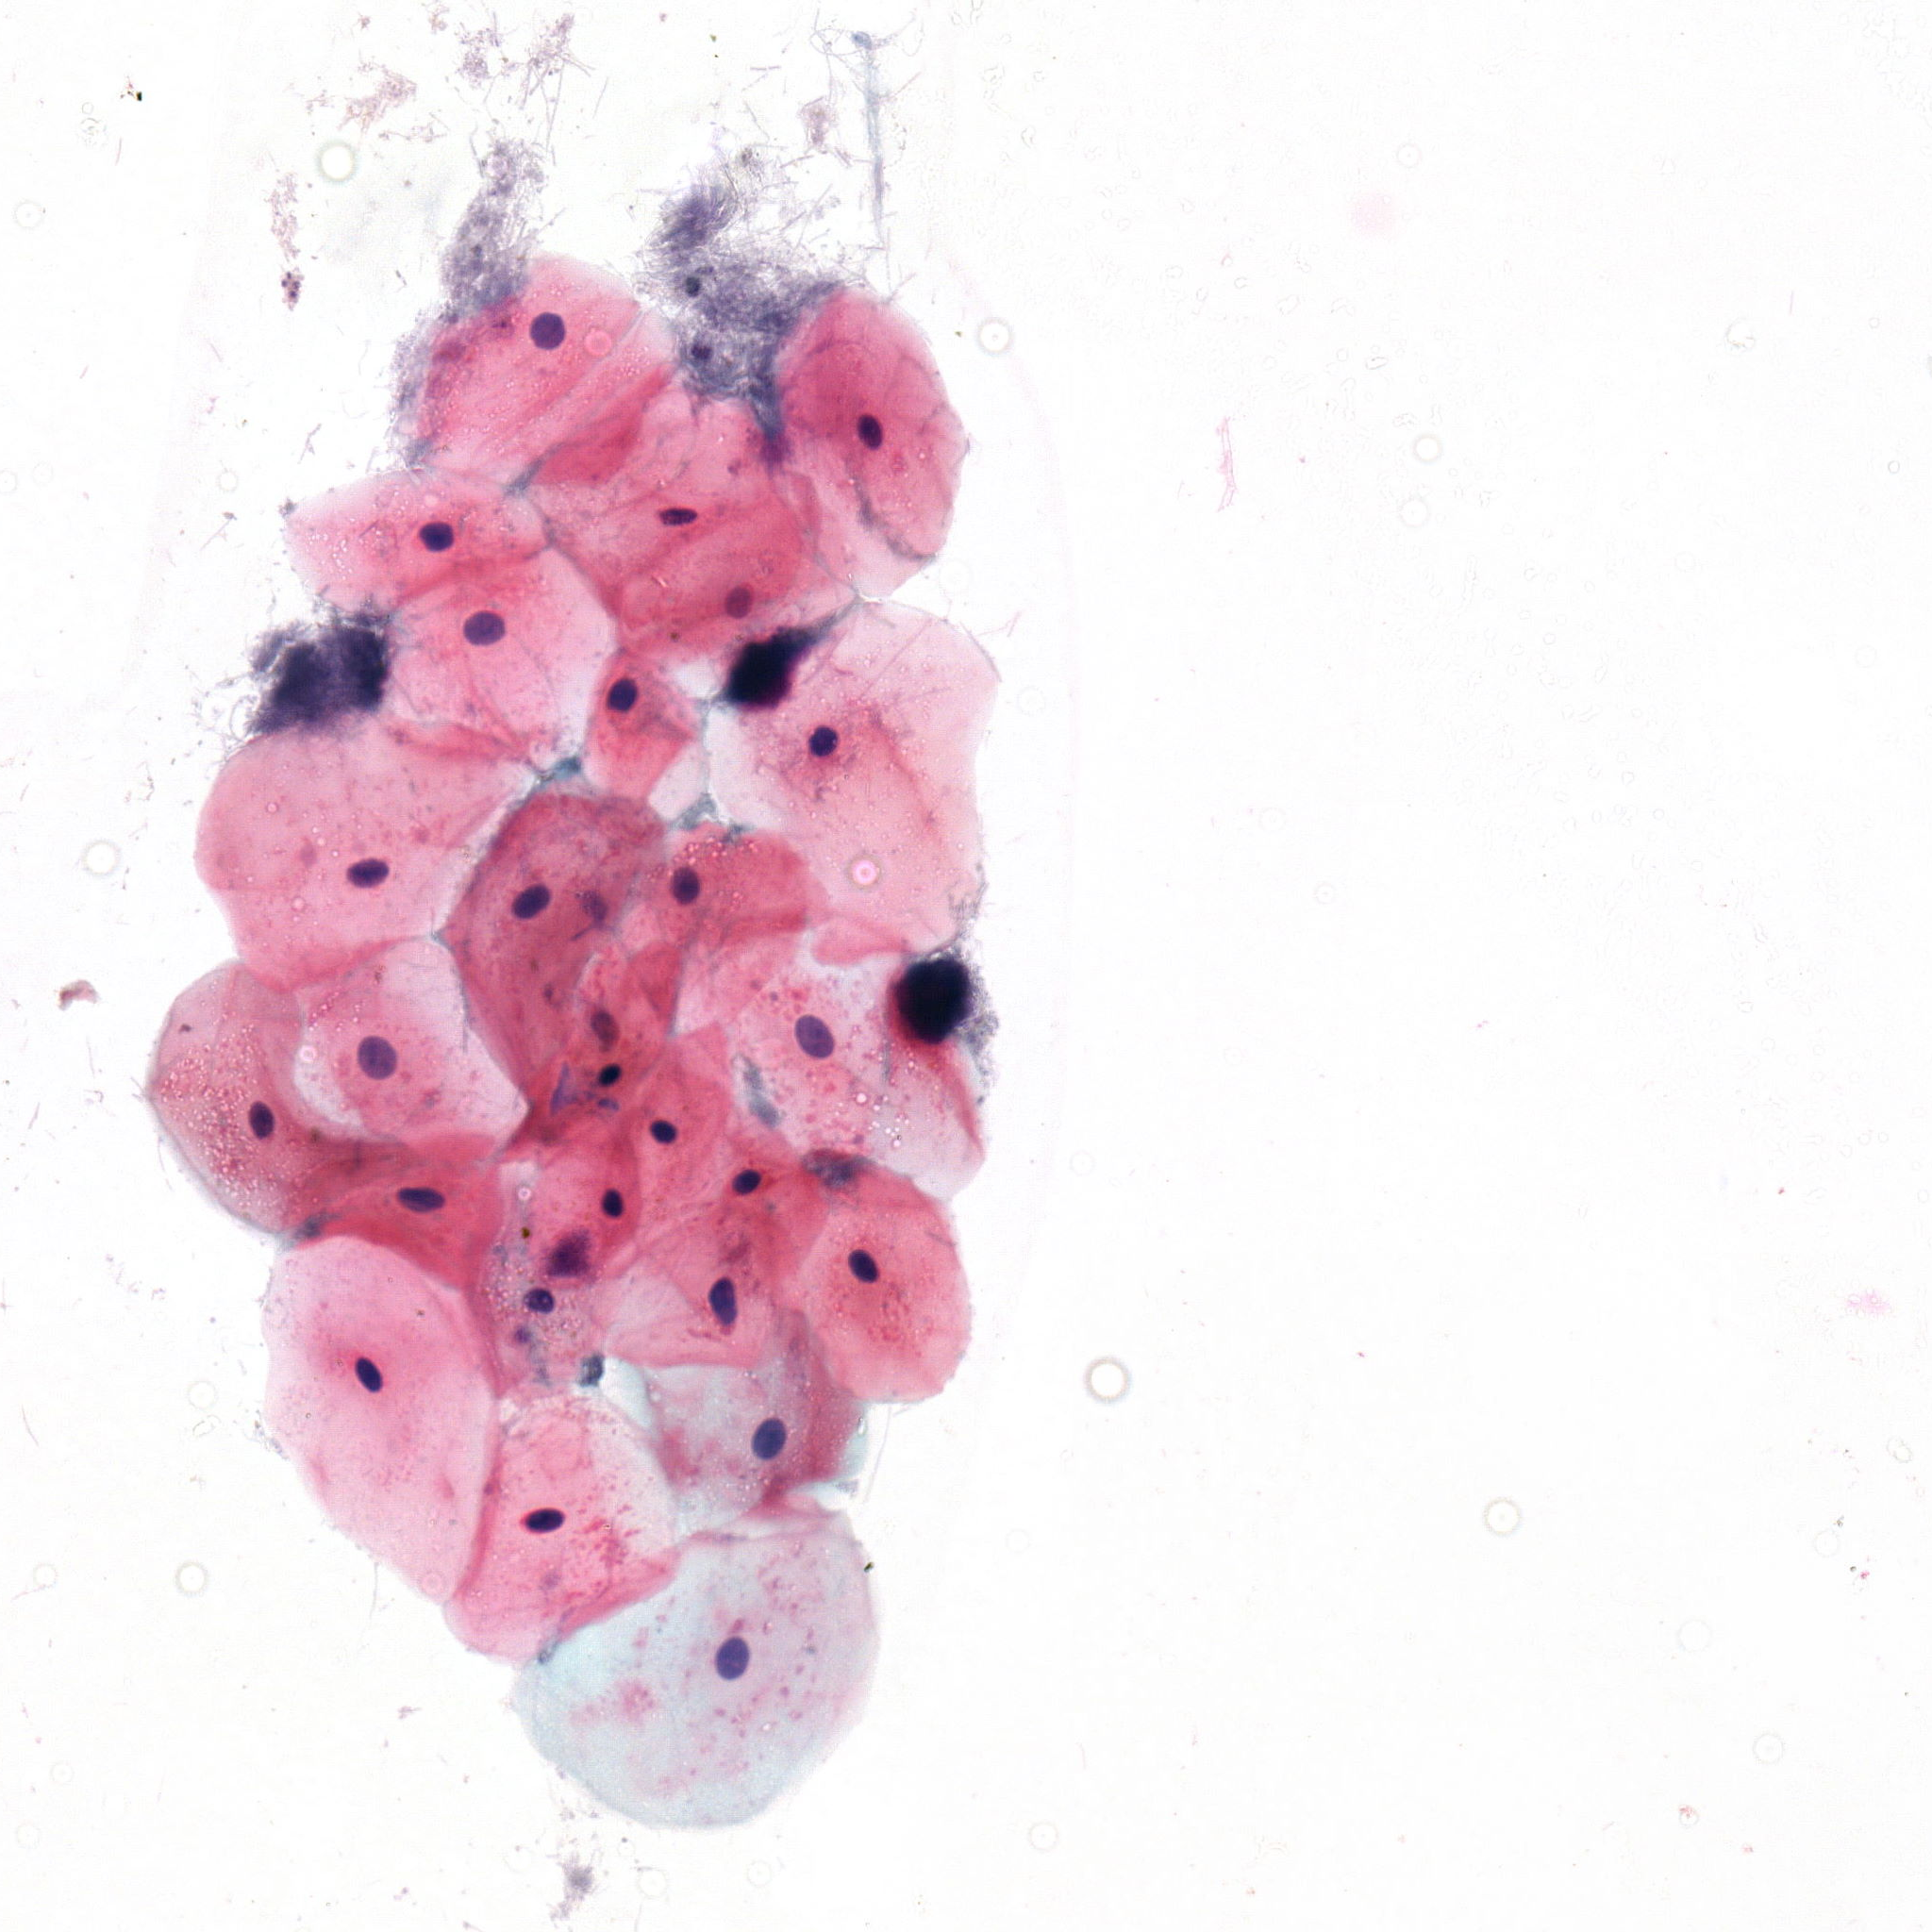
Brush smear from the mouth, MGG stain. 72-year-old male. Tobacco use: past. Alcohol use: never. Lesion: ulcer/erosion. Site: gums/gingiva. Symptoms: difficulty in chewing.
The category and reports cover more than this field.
The sample was graded category I on a scale from I to IV: benign squamous cells without atypia.
First report, for the patient: Normal.
Second report, for this slide: NILM.
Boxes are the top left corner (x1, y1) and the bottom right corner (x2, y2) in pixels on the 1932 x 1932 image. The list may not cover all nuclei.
Nuclei: x1=531, y1=312, x2=564, y2=349; x1=856, y1=413, x2=884, y2=453; x1=658, y1=505, x2=697, y2=525; x1=419, y1=521, x2=455, y2=555; x1=727, y1=583, x2=754, y2=618; x1=463, y1=609, x2=507, y2=647; x1=606, y1=678, x2=637, y2=711; x1=807, y1=726, x2=839, y2=758; x1=345, y1=858, x2=390, y2=891; x1=670, y1=867, x2=701, y2=906; x1=512, y1=883, x2=549, y2=920; x1=575, y1=890, x2=607, y2=921; x1=591, y1=1011, x2=618, y2=1052; x1=795, y1=1014, x2=834, y2=1059; x1=358, y1=1035, x2=396, y2=1079; x1=249, y1=1101, x2=274, y2=1140; x1=651, y1=1120, x2=677, y2=1143; x1=732, y1=1169, x2=760, y2=1195; x1=395, y1=1187, x2=443, y2=1213; x1=602, y1=1189, x2=624, y2=1217; x1=848, y1=1249, x2=878, y2=1281; x1=708, y1=1276, x2=736, y2=1324; x1=525, y1=1289, x2=554, y2=1312; x1=356, y1=1357, x2=382, y2=1392; x1=752, y1=1418, x2=786, y2=1459; x1=519, y1=1508, x2=566, y2=1533; x1=714, y1=1636, x2=751, y2=1681